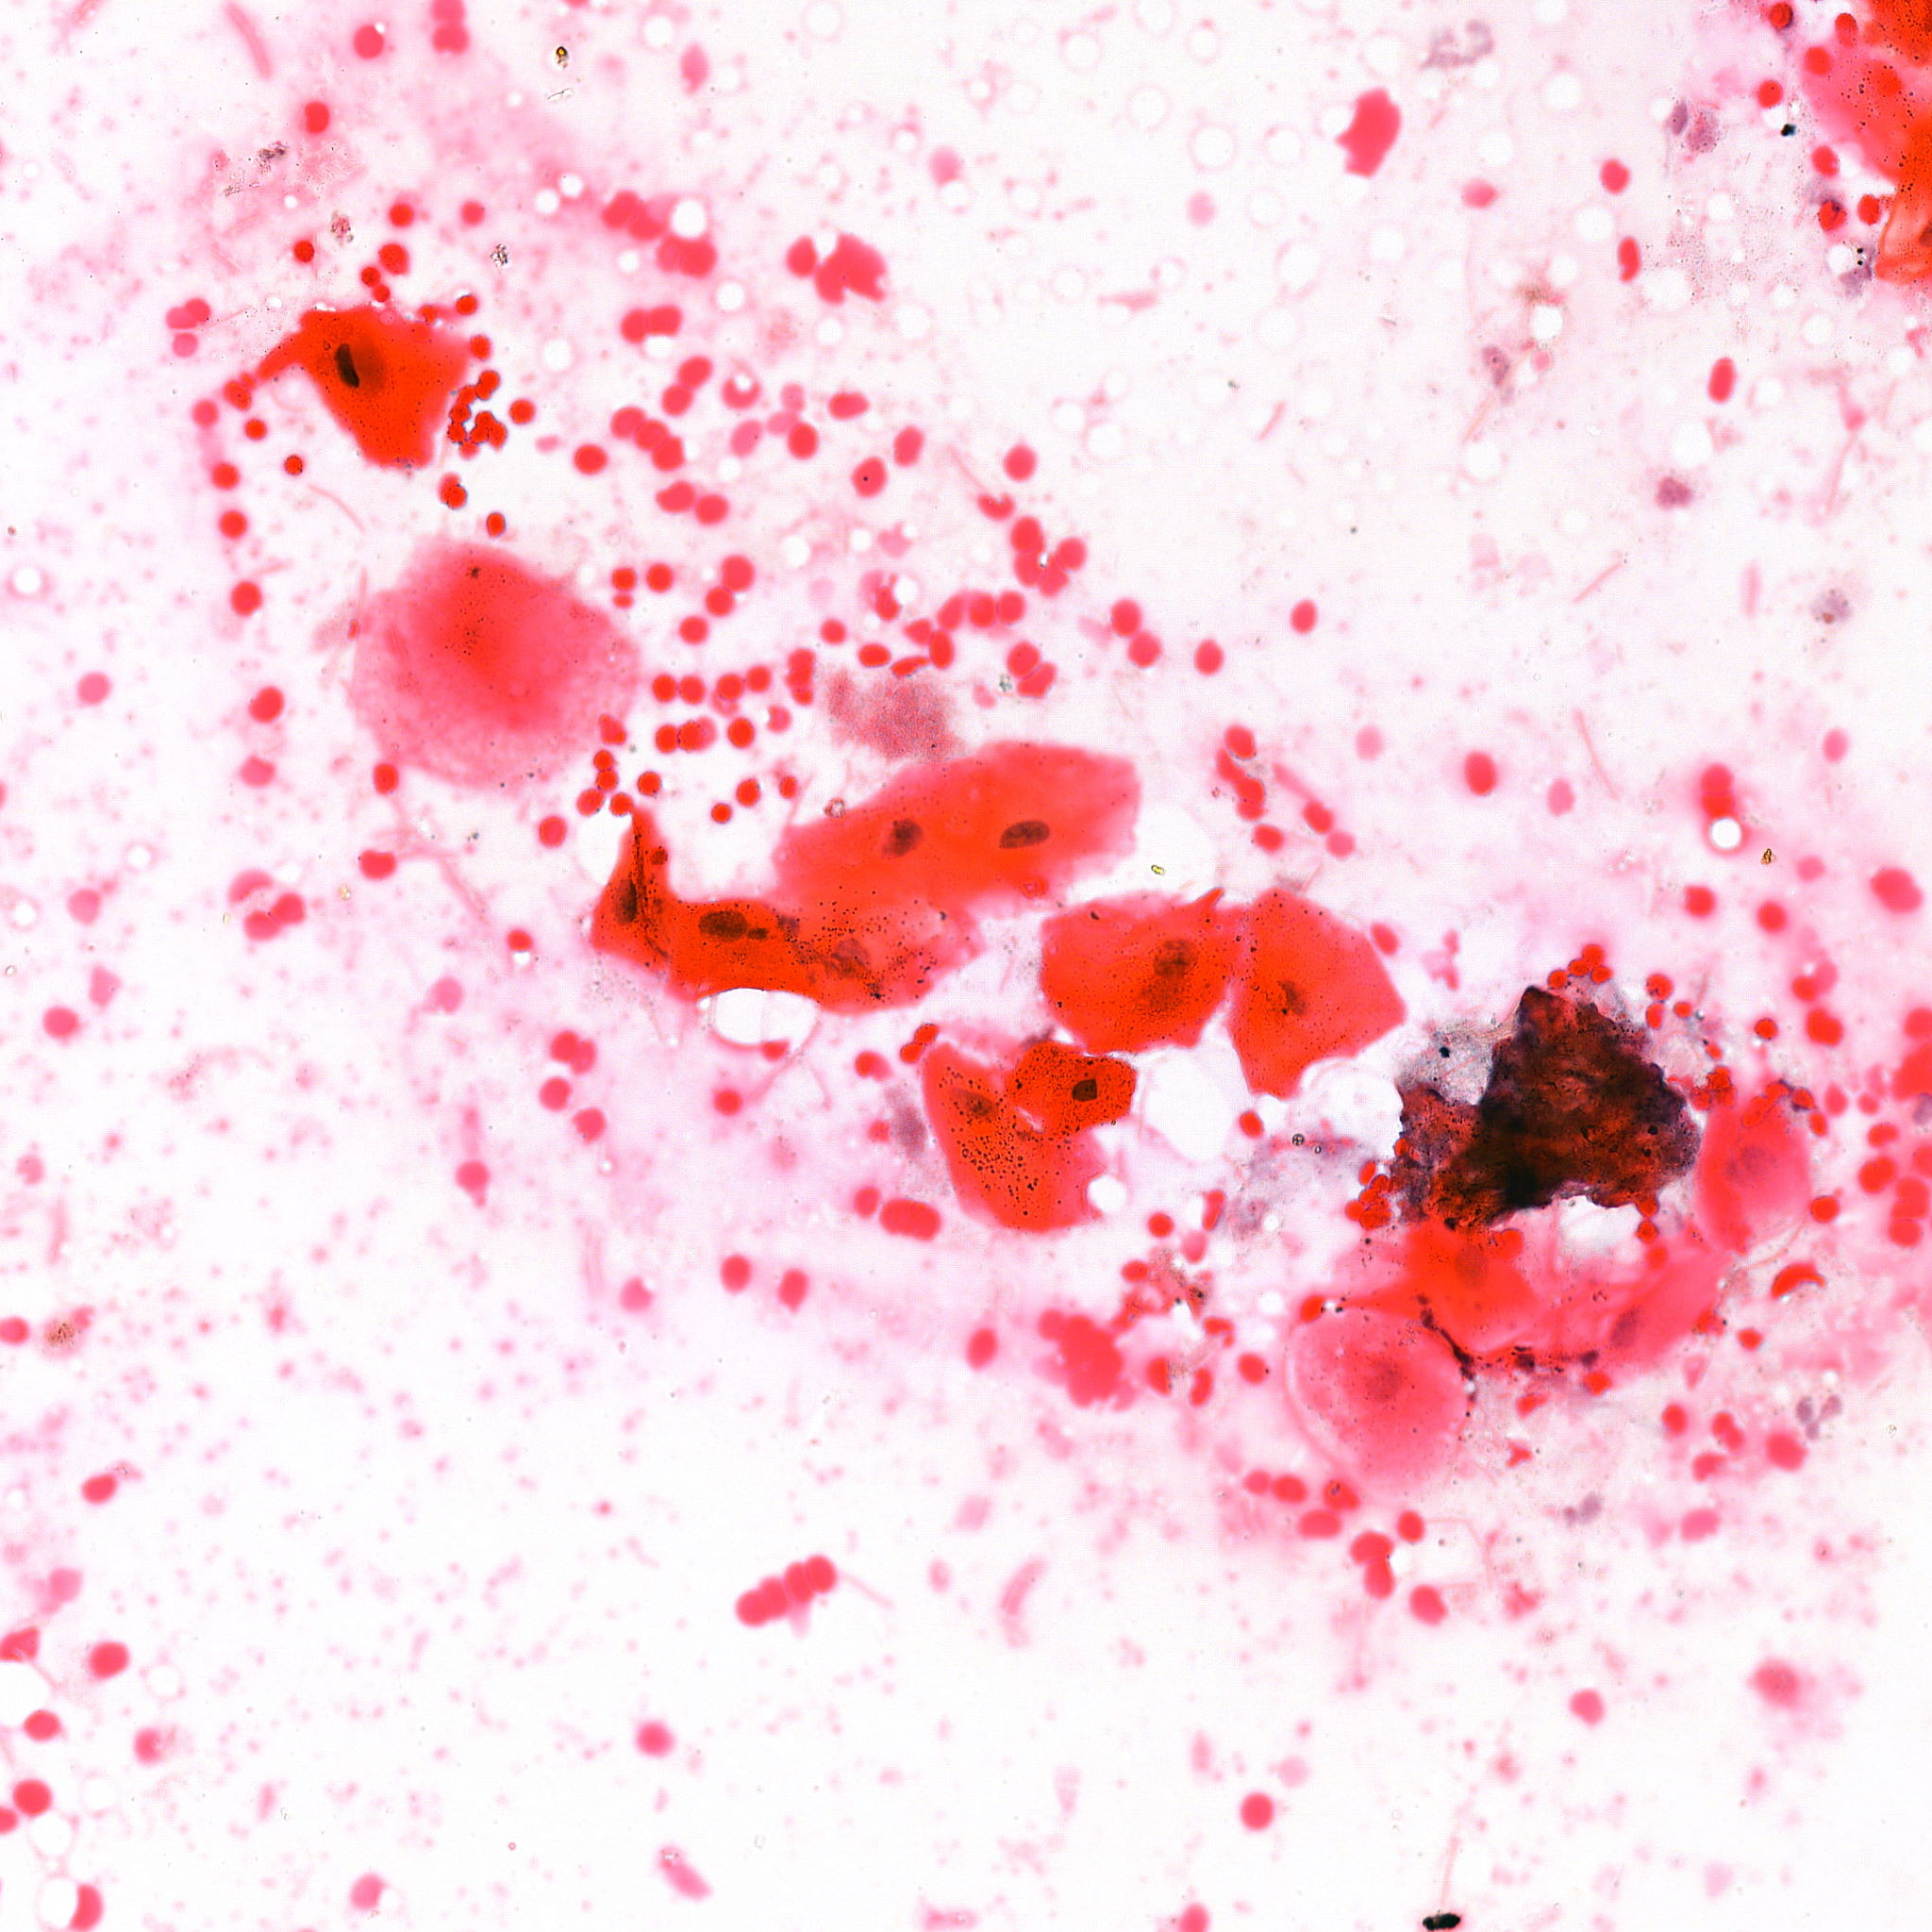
Brush smear from the mouth, Pap stain.
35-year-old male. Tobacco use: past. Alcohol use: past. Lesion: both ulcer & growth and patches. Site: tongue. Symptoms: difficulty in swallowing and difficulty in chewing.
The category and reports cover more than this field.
Cytological category of the sample: IV of IV, malignant cells.
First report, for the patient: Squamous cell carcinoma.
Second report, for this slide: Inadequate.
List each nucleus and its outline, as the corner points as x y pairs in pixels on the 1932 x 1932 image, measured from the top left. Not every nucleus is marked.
Nucleus at [357 341 357 357 362 373 375 391 381 391 388 379 388 362 374 340 360 337]
Nucleus at [998 841 998 845 1001 848 1031 846 1045 839 1047 825 1042 821 1027 821 1018 824 1008 828]
Nucleus at [886 846 887 852 893 856 902 856 914 849 922 835 920 825 909 819 894 820 891 824 890 838]
Nucleus at [699 916 698 929 703 935 725 941 745 937 748 927 744 913 737 907 725 907 720 909 713 908 705 911]
Nucleus at [1154 958 1157 974 1168 981 1178 981 1186 978 1193 972 1197 965 1196 950 1190 941 1186 941 1175 941 1168 943 1163 948 1161 956]
Nucleus at [1282 985 1291 1012 1294 1015 1307 1013 1307 1001 1297 986 1291 982 1285 982]
Nucleus at [1075 1084 1072 1096 1074 1099 1094 1100 1097 1097 1097 1084 1091 1079 1085 1079]
Nucleus at [962 1092 964 1106 974 1114 988 1115 991 1112 992 1106 989 1098 979 1093]
Nucleus at [1456 1259 1457 1277 1464 1286 1476 1286 1485 1276 1485 1260 1483 1256 1474 1246 1468 1246 1461 1251]
Nucleus at [1370 1384 1370 1391 1373 1397 1378 1400 1385 1400 1392 1396 1399 1386 1399 1369 1396 1363 1392 1360 1380 1361 1377 1365 1378 1371]